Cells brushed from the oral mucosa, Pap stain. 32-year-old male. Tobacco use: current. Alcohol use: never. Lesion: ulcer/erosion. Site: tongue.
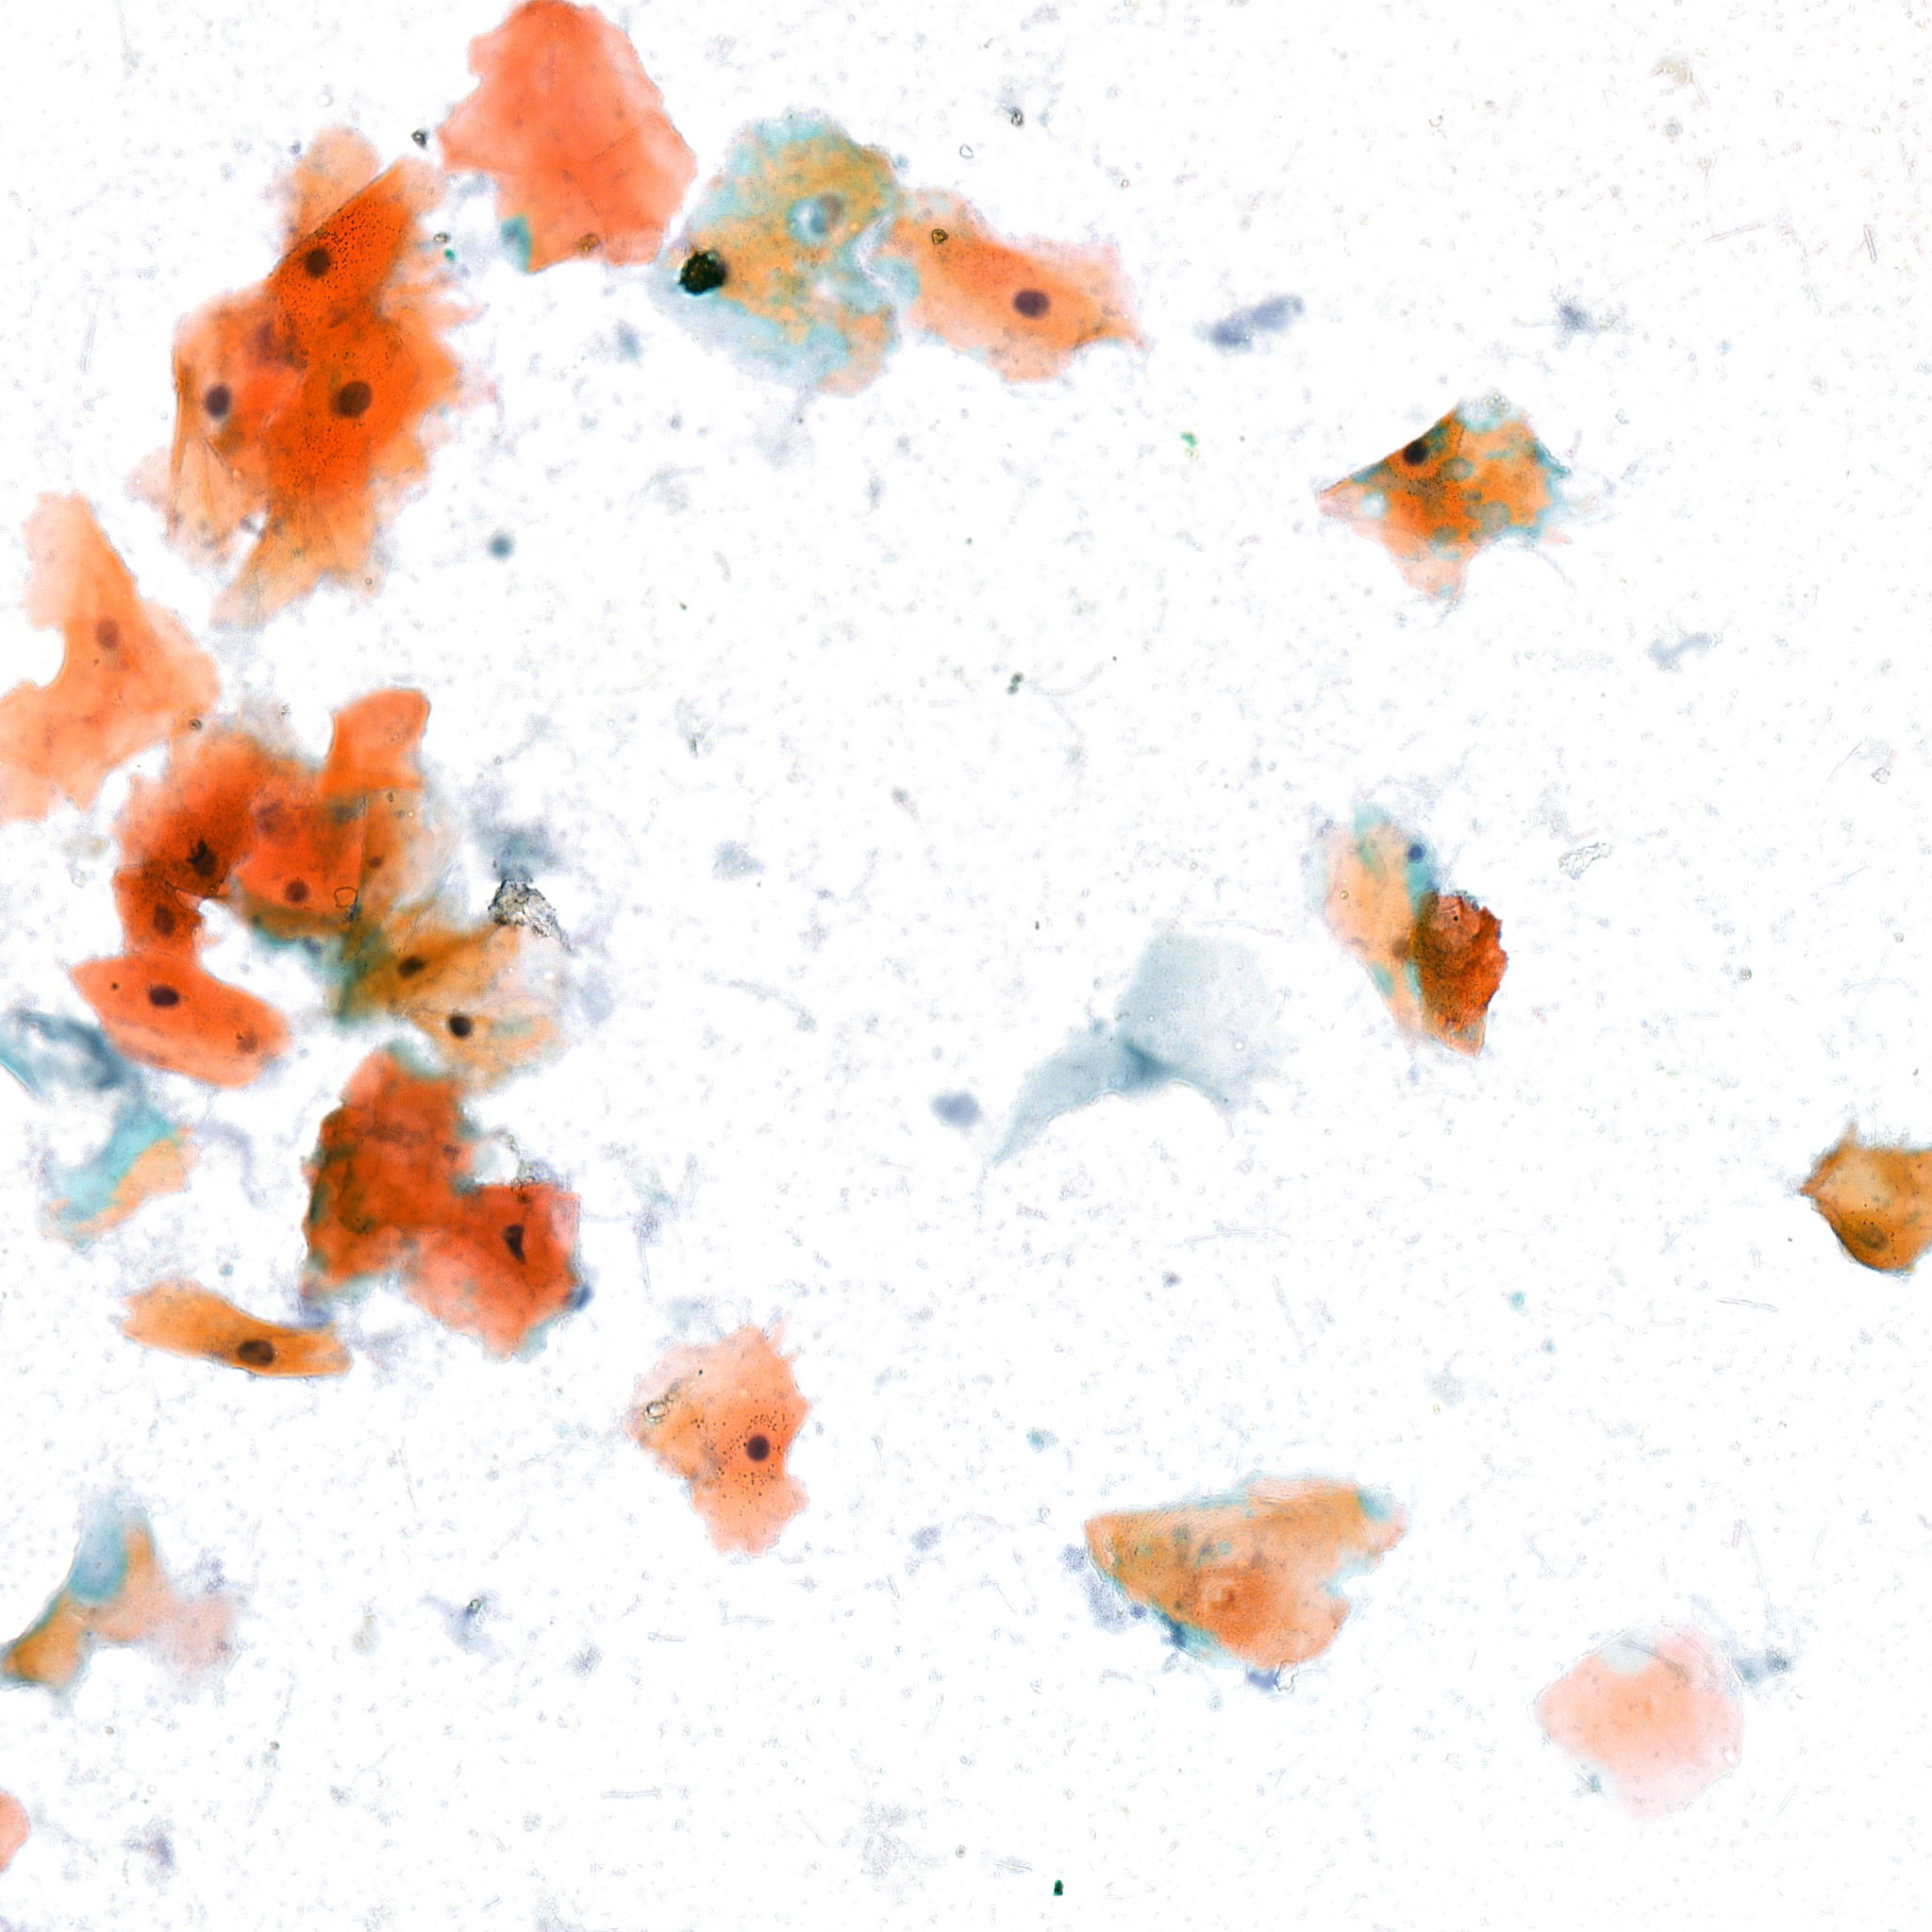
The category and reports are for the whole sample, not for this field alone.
Sample category I (scale I to IV): benign squamous cells without atypia.
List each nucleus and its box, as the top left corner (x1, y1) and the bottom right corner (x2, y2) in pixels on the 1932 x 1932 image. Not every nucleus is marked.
Nuclei: x1=306, y1=246, x2=331, y2=277; x1=1013, y1=290, x2=1052, y2=319; x1=329, y1=382, x2=372, y2=417; x1=204, y1=384, x2=231, y2=419; x1=99, y1=620, x2=118, y2=647; x1=192, y1=852, x2=216, y2=875; x1=284, y1=878, x2=308, y2=905; x1=156, y1=903, x2=175, y2=940; x1=399, y1=959, x2=425, y2=976; x1=147, y1=984, x2=179, y2=1008; x1=450, y1=1015, x2=471, y2=1037; x1=1858, y1=1225, x2=1887, y2=1249; x1=235, y1=1340, x2=275, y2=1369; x1=746, y1=1434, x2=769, y2=1462
Patient's initial cytology report: Normal.
Review of this slide: NILM.